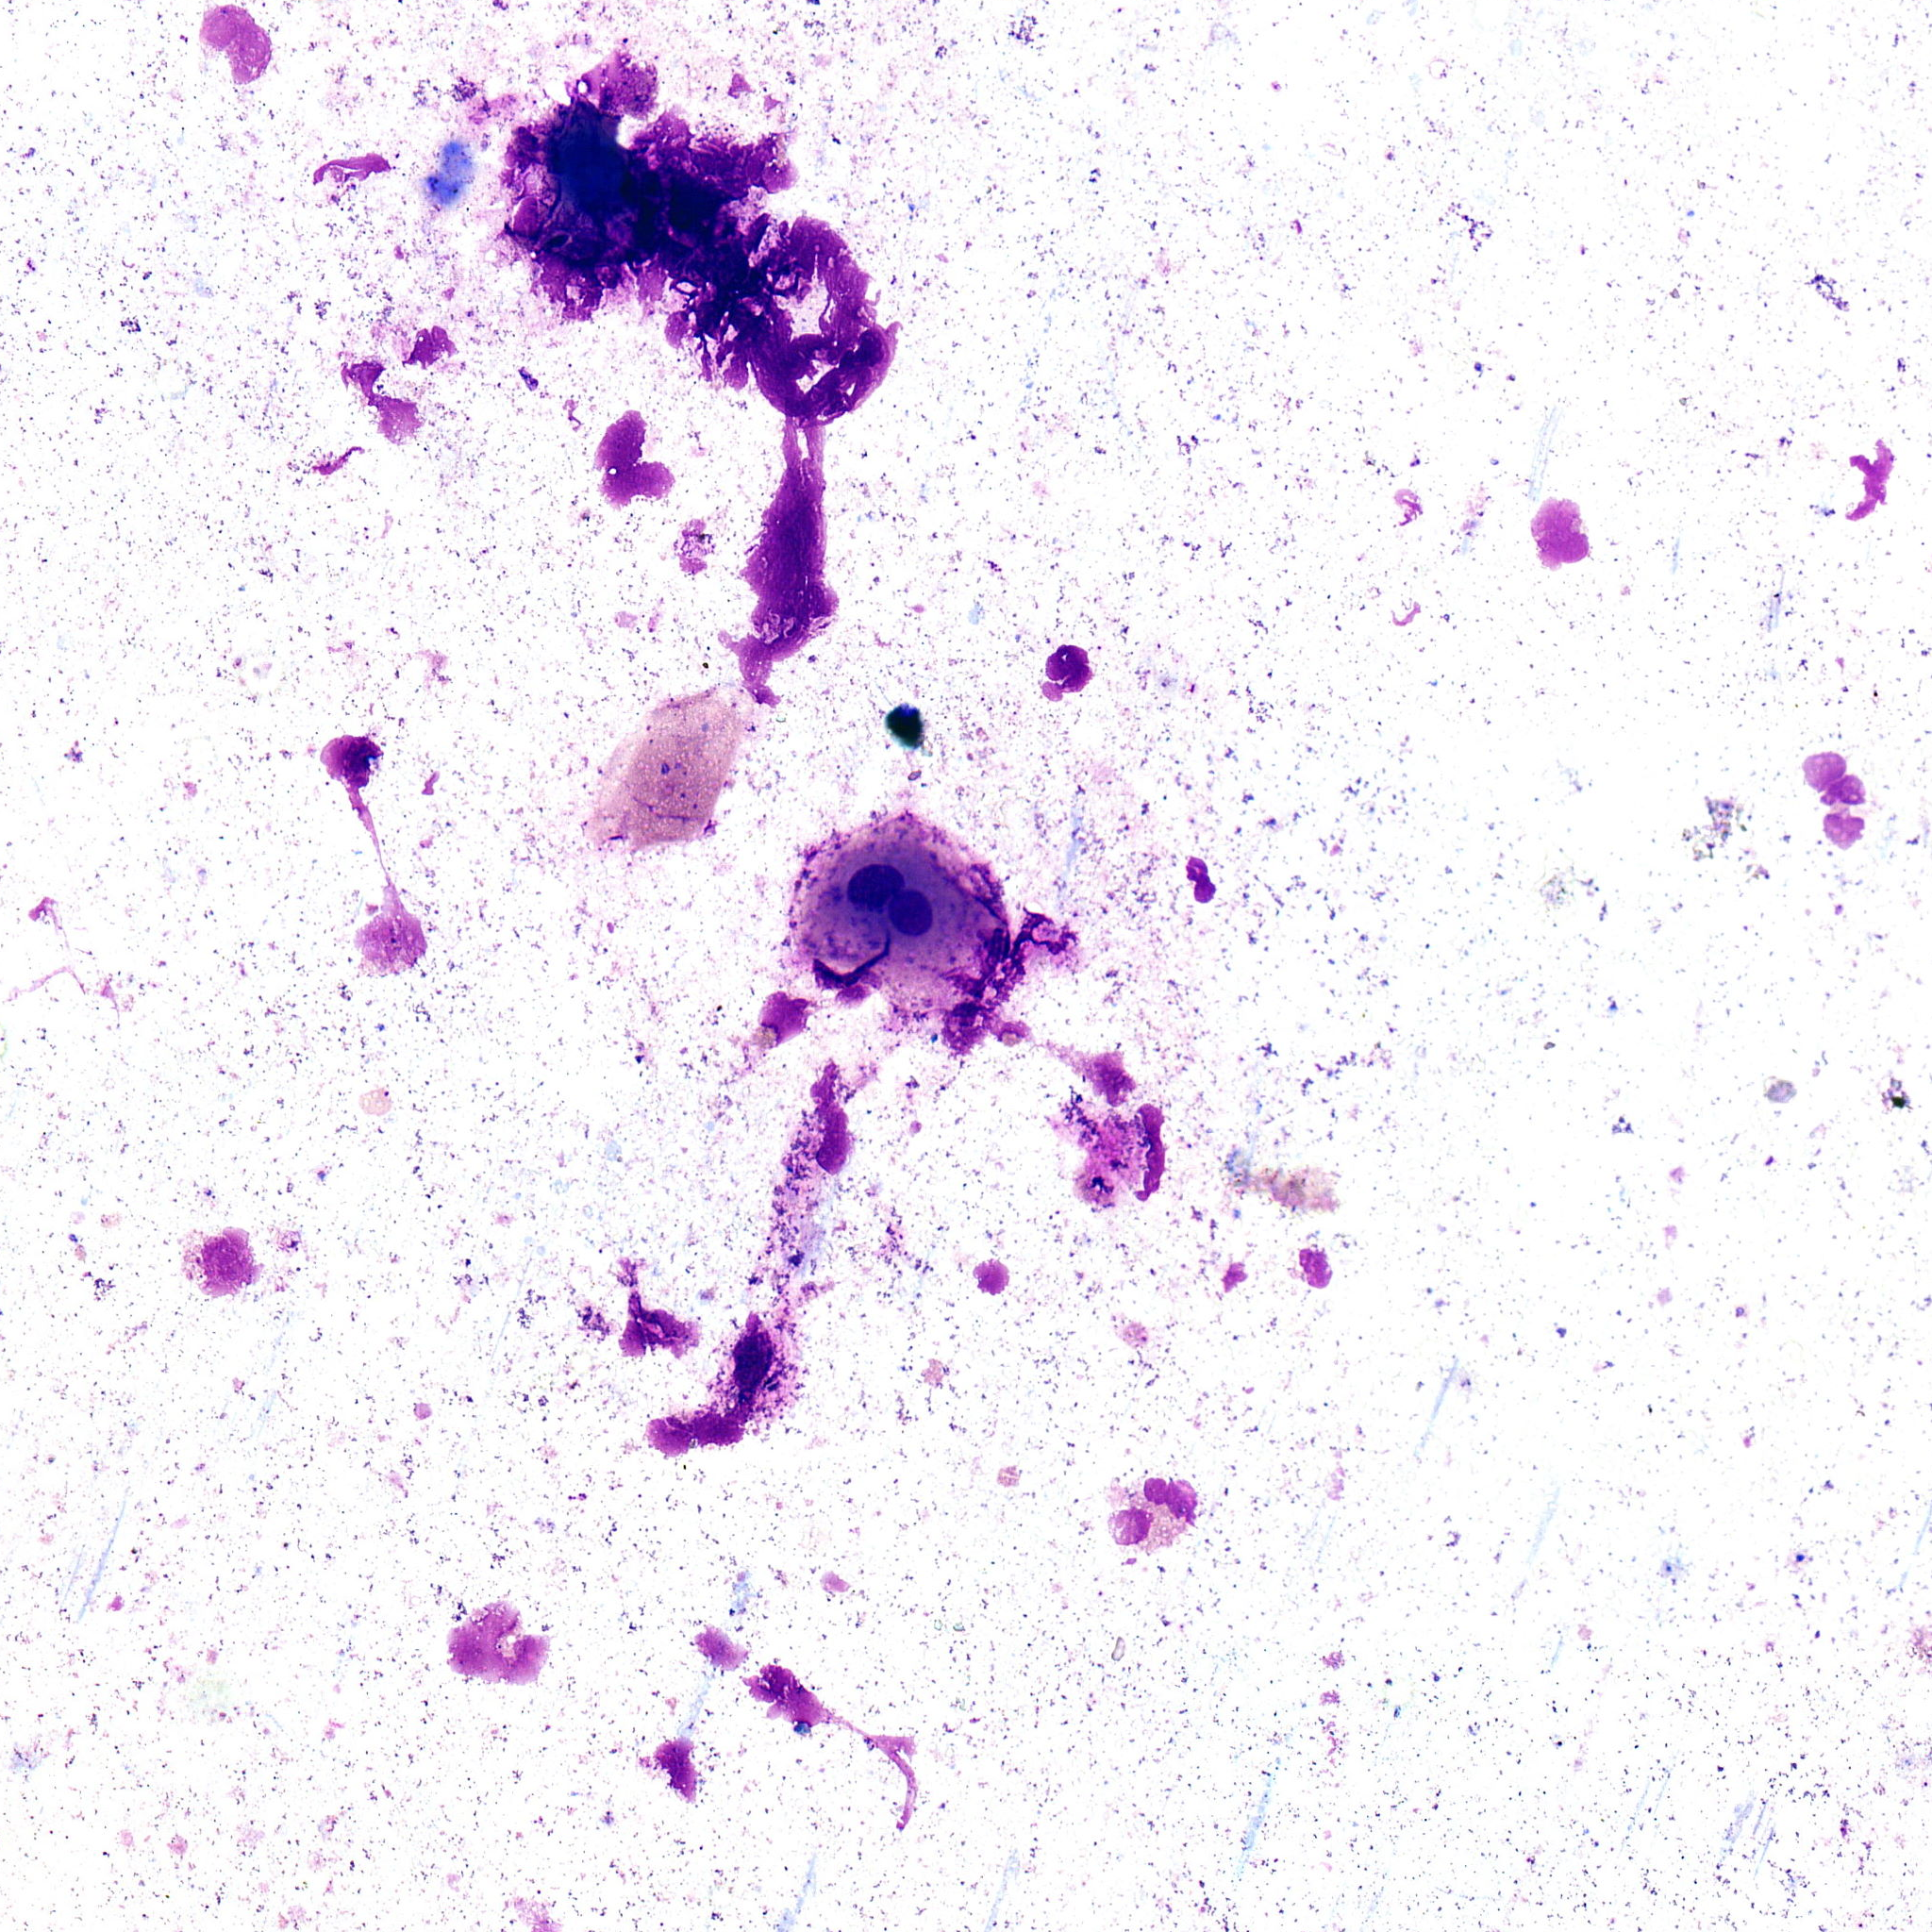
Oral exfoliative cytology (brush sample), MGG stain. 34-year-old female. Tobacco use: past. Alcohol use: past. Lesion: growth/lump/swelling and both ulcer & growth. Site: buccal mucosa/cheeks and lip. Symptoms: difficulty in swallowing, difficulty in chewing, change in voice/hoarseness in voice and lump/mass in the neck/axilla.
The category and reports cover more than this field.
The sample was graded category I on a scale from I to IV: normal or benign squamous epithelial cells, no cytological atypia.
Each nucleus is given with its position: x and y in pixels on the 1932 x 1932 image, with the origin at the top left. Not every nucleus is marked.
Nuclei: x=876, y=888; x=910, y=912
Original report on the patient: Normal.
Later read of this slide: Normal.